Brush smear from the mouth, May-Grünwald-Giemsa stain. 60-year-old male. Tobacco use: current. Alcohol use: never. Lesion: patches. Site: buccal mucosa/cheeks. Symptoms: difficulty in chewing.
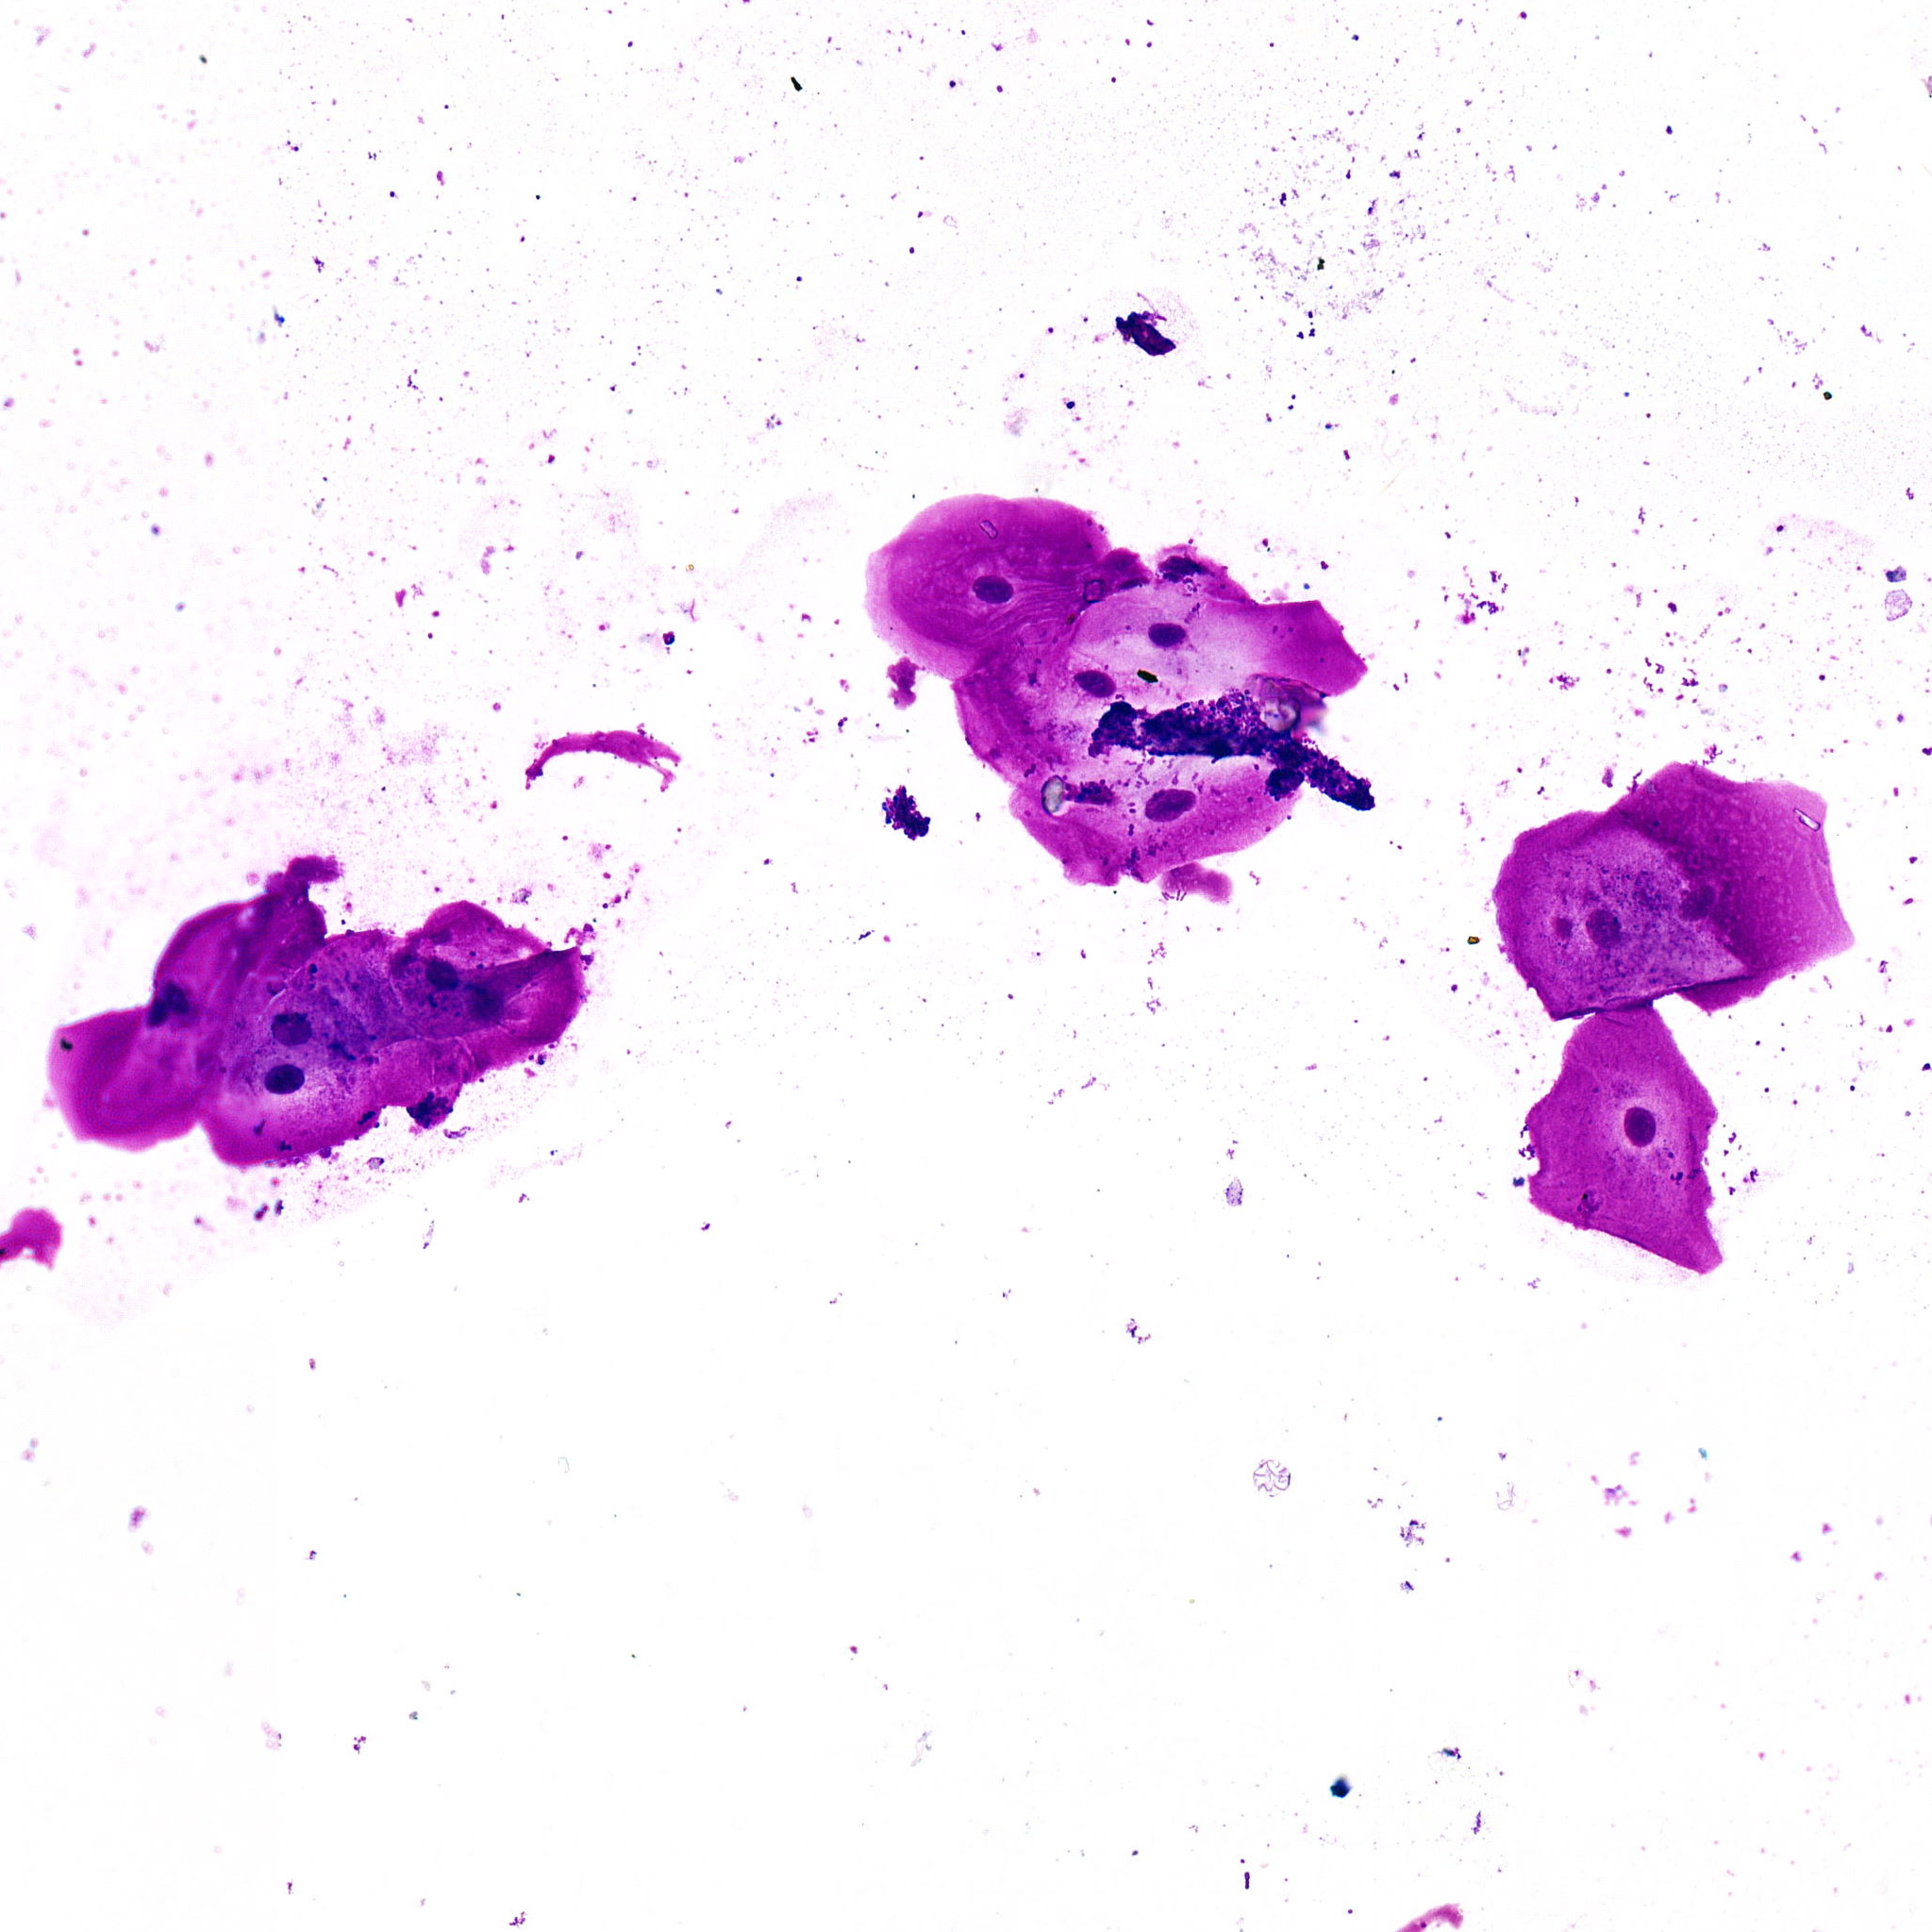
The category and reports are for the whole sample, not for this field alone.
Sample category I (scale I to IV): benign squamous cells without atypia.
First report, for the patient: Normal.
Second report, for this slide: NILM.
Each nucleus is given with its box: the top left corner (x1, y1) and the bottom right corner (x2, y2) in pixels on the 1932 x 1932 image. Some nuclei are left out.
Nuclei: x1=1094, y1=548, x2=1137, y2=574; x1=973, y1=575, x2=1015, y2=603; x1=1149, y1=623, x2=1187, y2=646; x1=1074, y1=669, x2=1118, y2=699; x1=1144, y1=790, x2=1197, y2=823; x1=1681, y1=888, x2=1714, y2=919; x1=1588, y1=910, x2=1623, y2=949; x1=1549, y1=917, x2=1574, y2=944; x1=423, y1=958, x2=459, y2=992; x1=166, y1=983, x2=189, y2=1014; x1=467, y1=981, x2=505, y2=1028; x1=149, y1=1000, x2=169, y2=1024; x1=270, y1=1012, x2=313, y2=1046; x1=264, y1=1063, x2=305, y2=1094; x1=1623, y1=1108, x2=1656, y2=1148